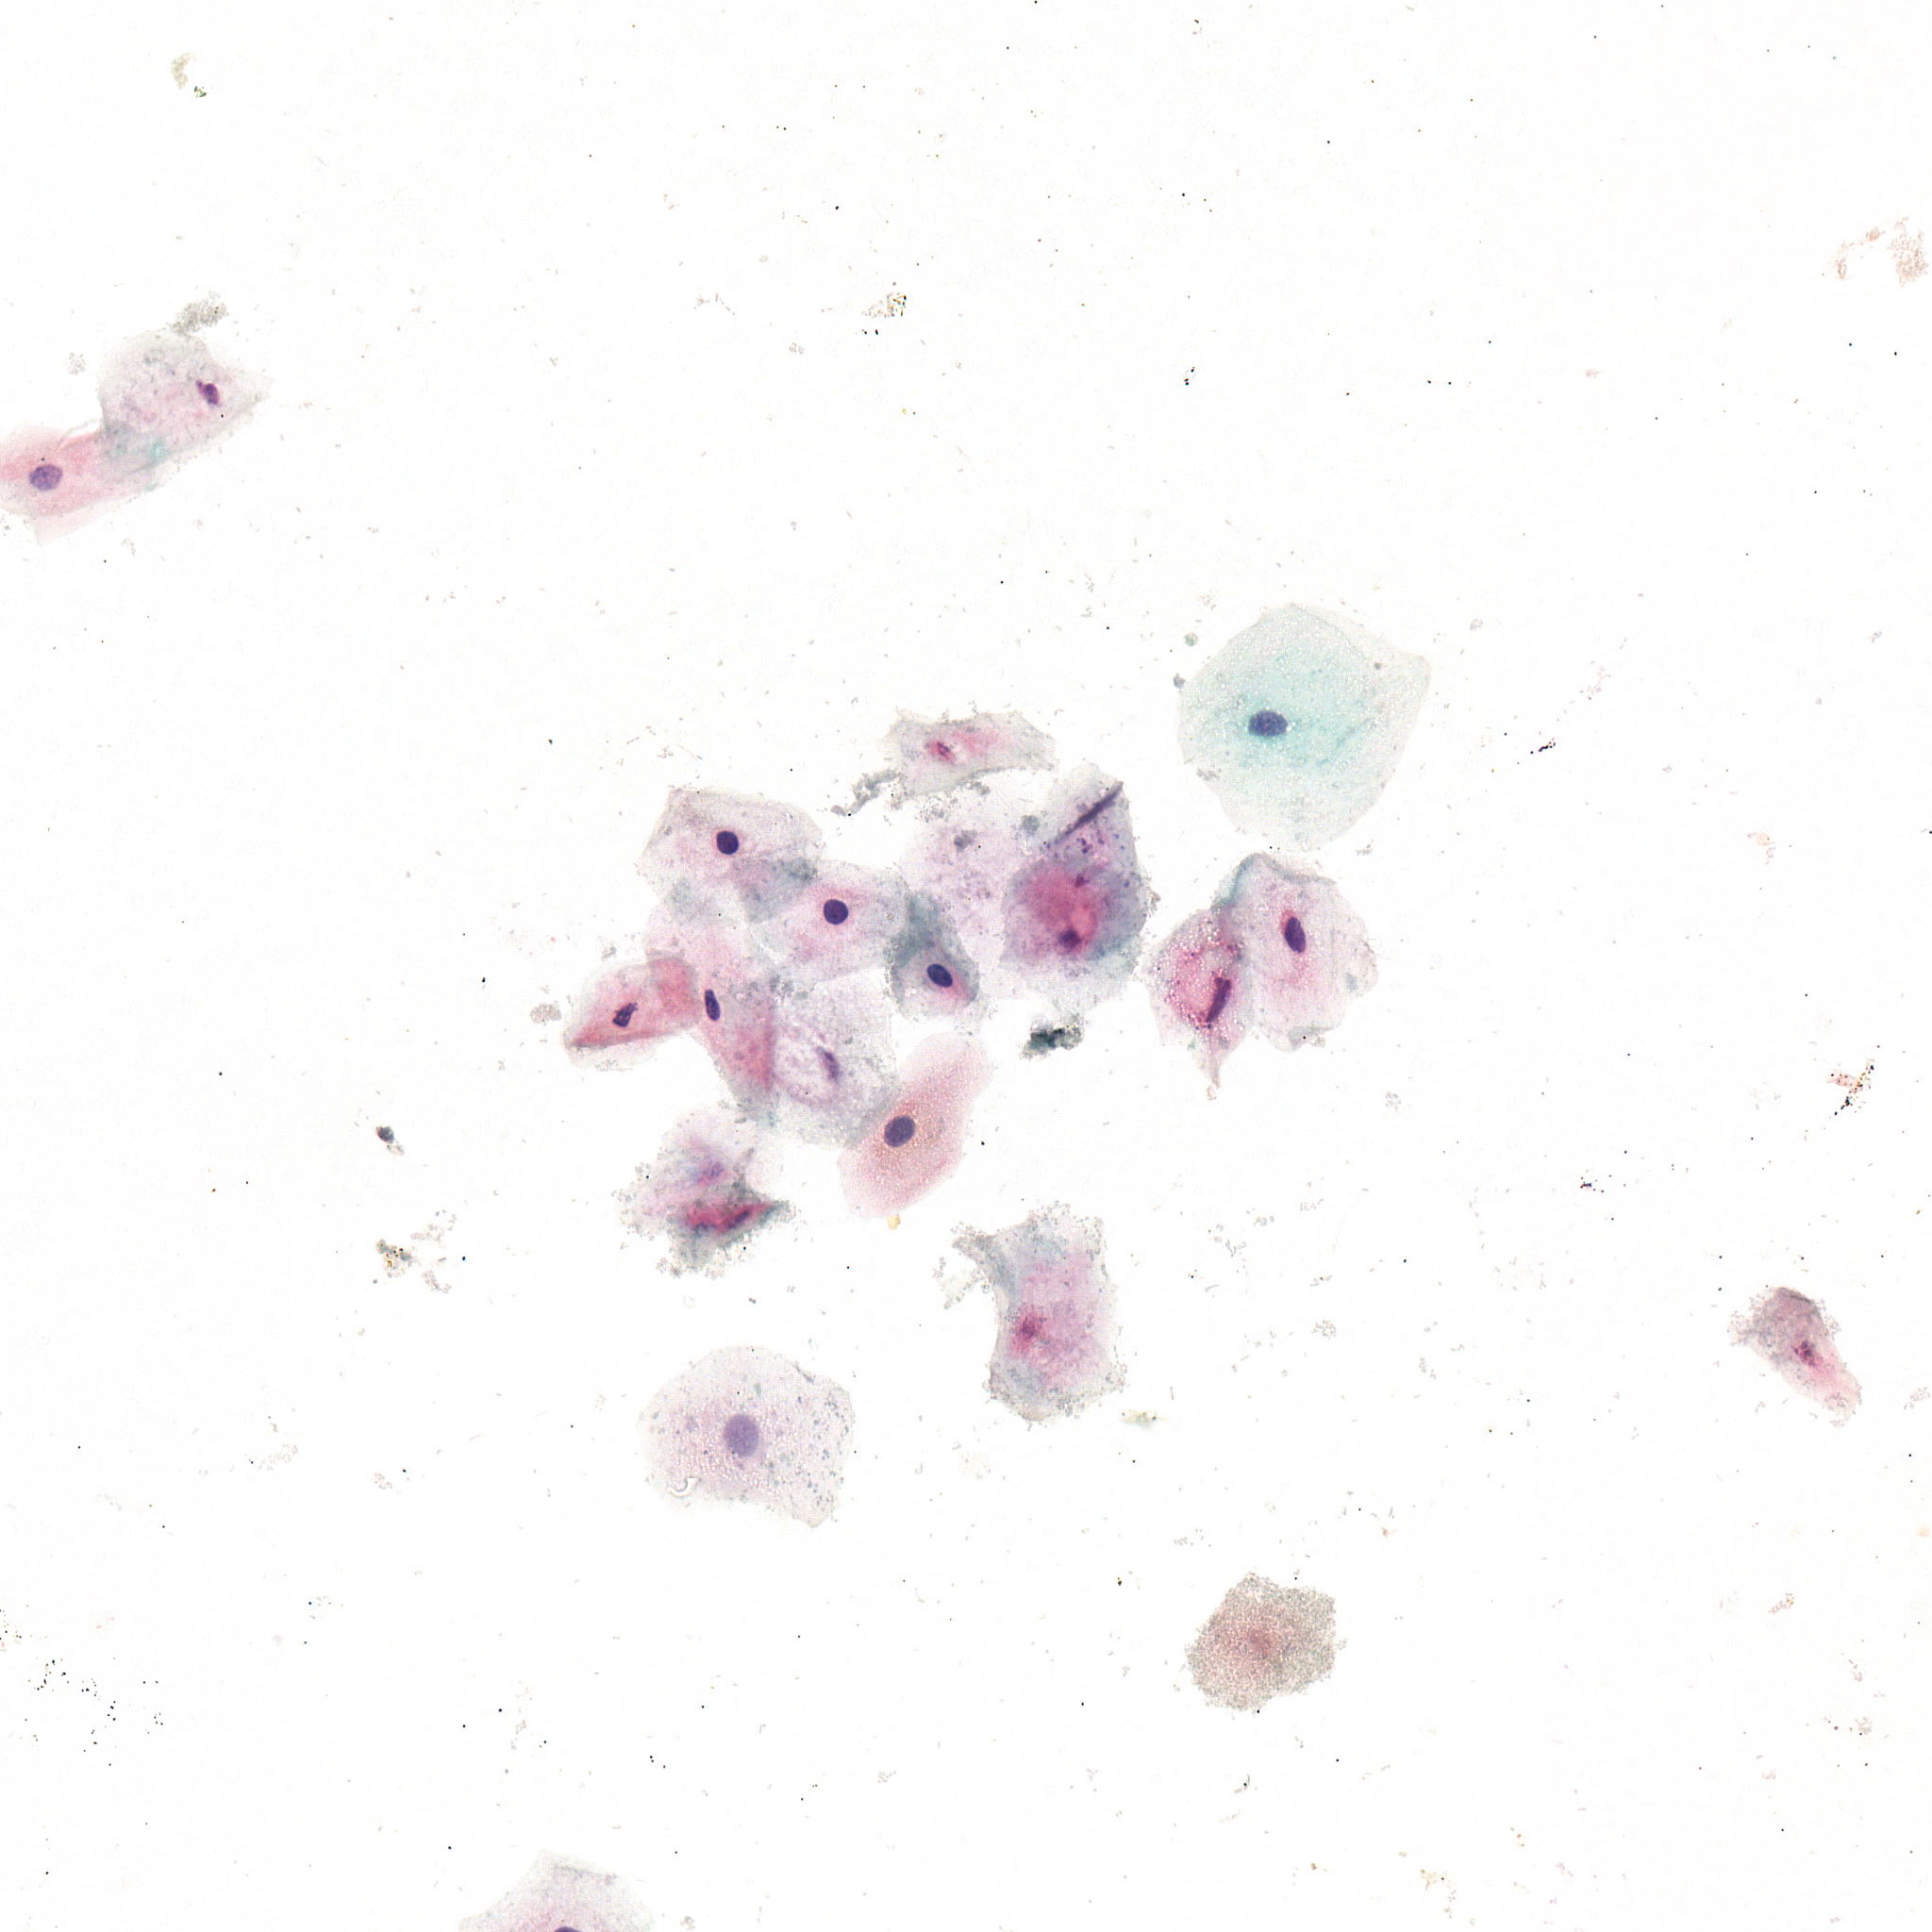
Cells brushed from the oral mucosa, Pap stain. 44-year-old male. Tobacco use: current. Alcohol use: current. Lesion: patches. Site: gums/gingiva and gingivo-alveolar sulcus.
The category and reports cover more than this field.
The sample was graded category I on a scale from I to IV: normal or benign squamous epithelial cells, no cytological atypia.
First report, for the patient: Absence of atypical or abnormal cells.
Second report, for this slide: Normal.
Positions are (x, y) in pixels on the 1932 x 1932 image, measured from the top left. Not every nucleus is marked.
Nuclei: (208, 393); (45, 478); (1267, 723); (727, 843); (835, 911); (1294, 935); (1069, 939); (941, 975); (711, 1005); (625, 1015); (899, 1131); (742, 1437)